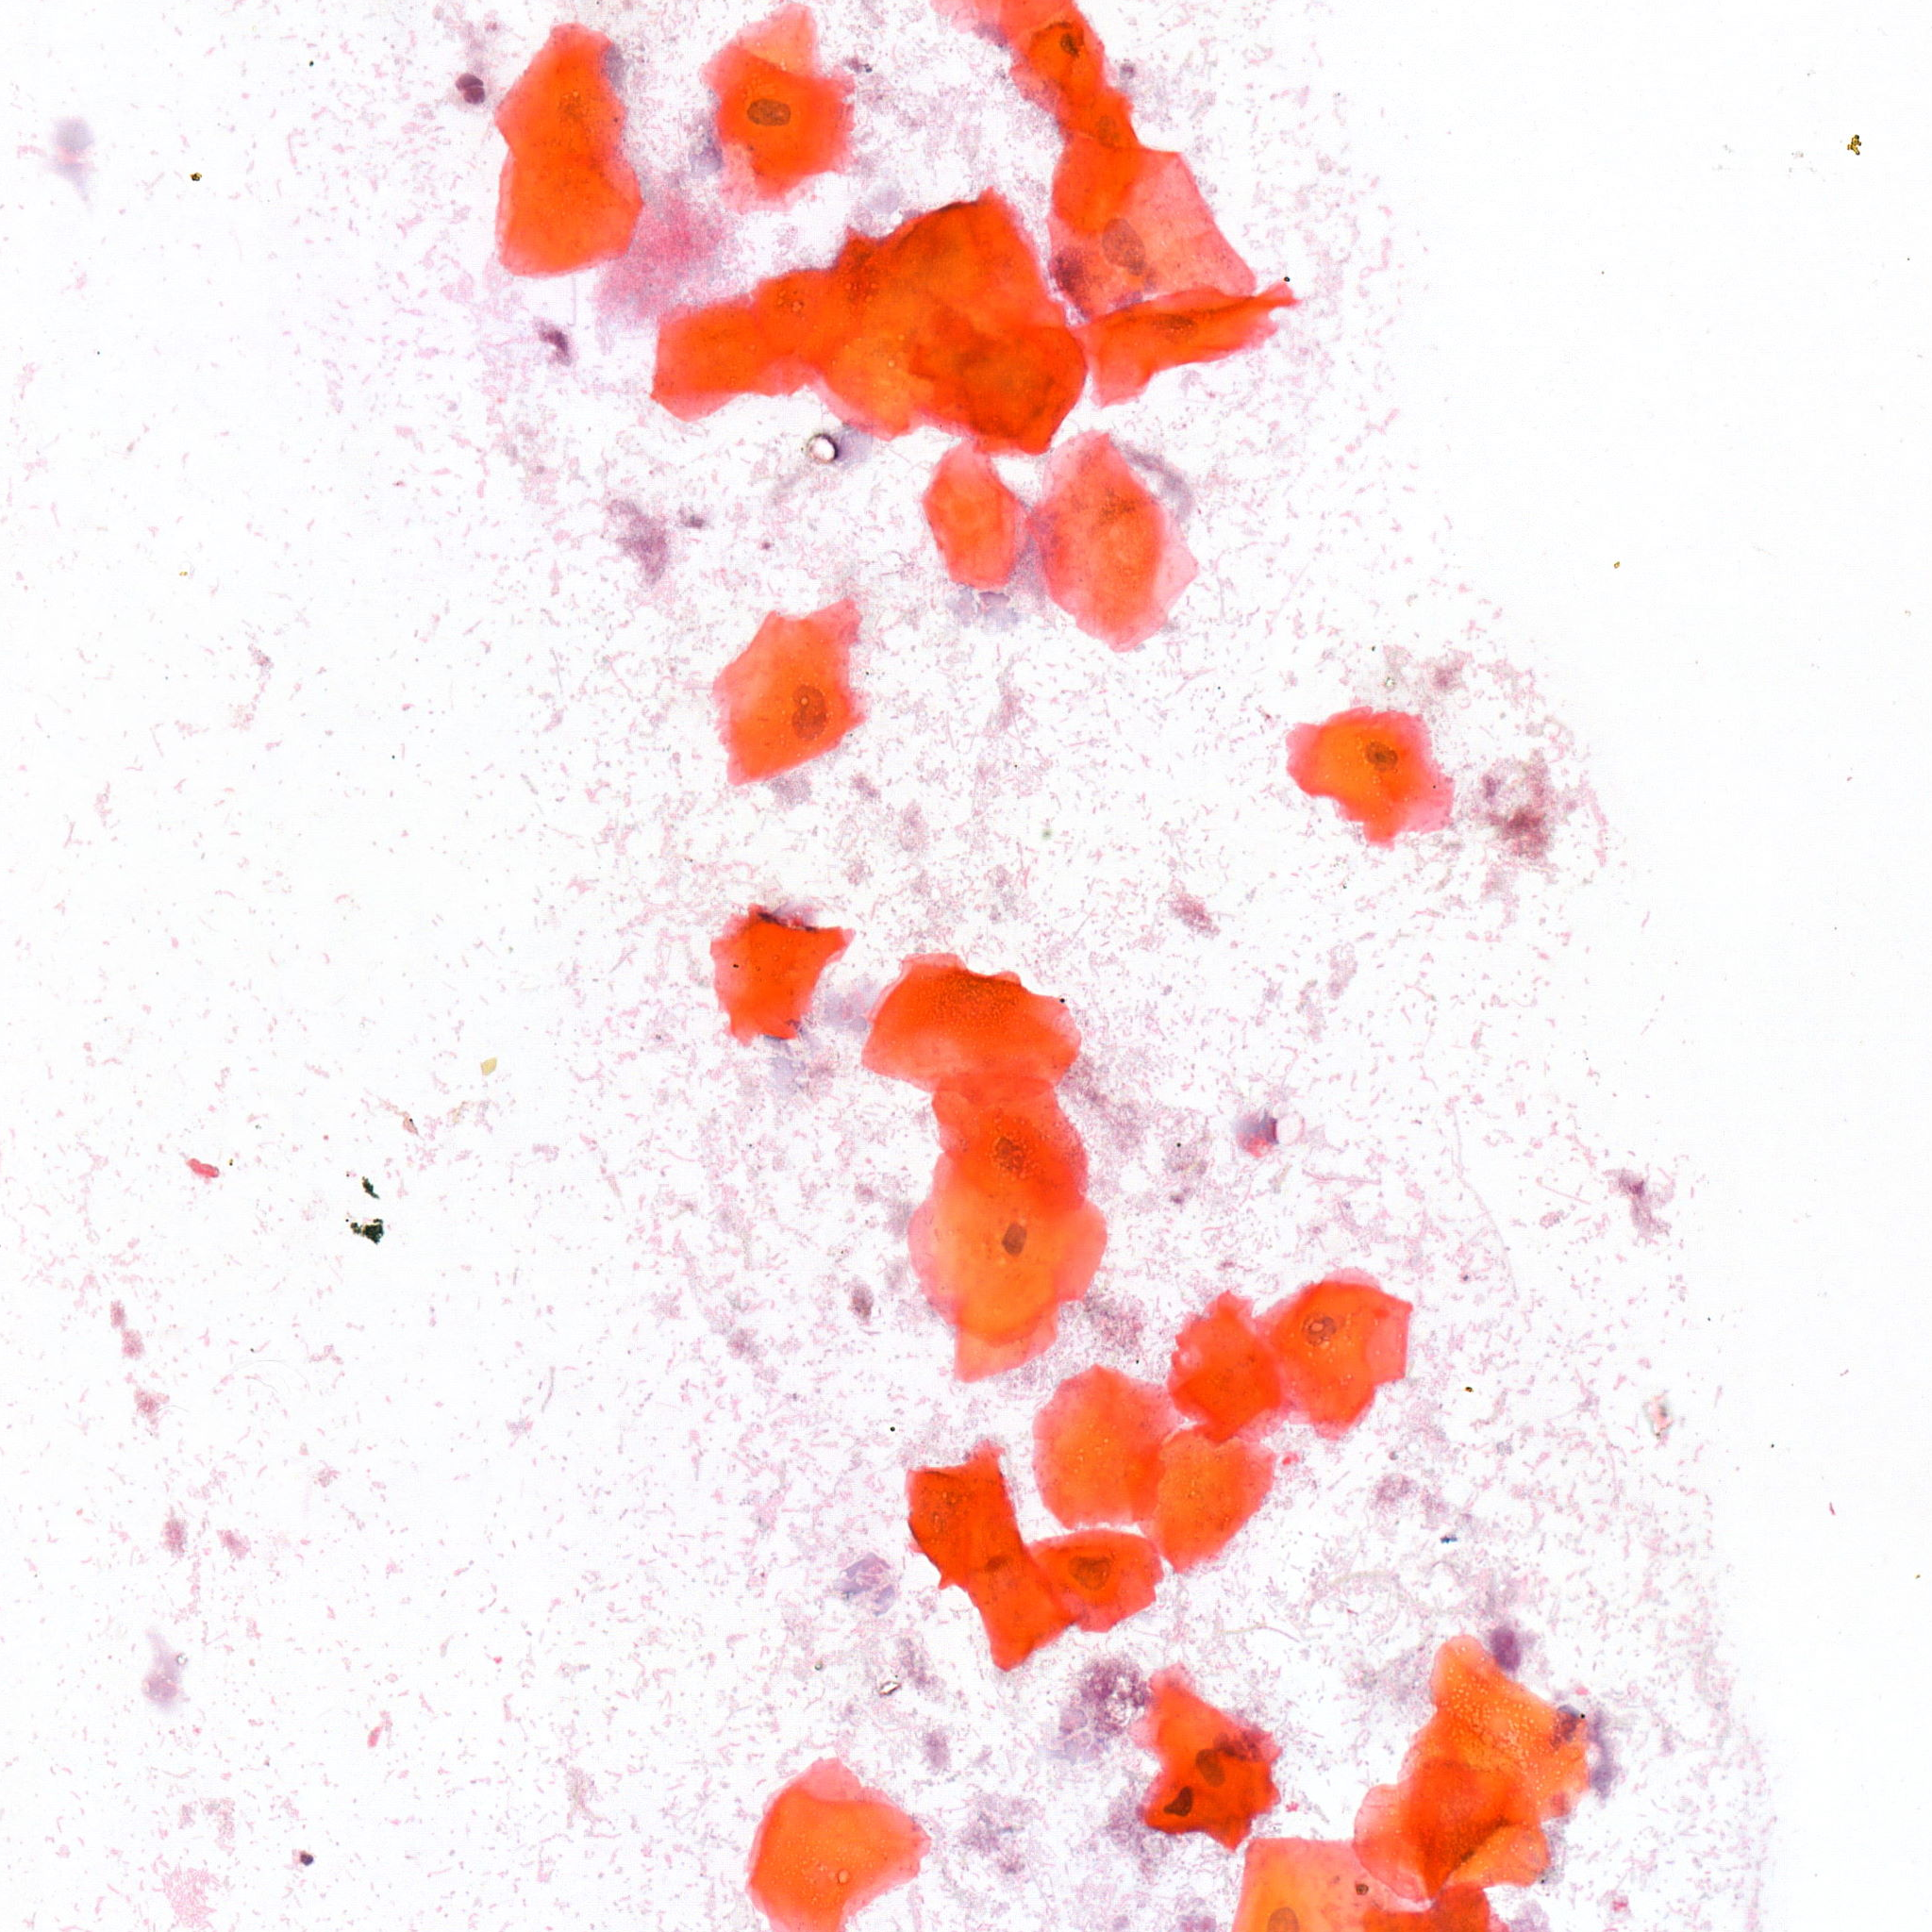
Brush smear from the mouth, Papanicolaou stain.
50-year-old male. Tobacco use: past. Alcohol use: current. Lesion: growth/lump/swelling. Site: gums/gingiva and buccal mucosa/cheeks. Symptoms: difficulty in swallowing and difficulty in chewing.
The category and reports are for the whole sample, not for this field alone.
The sample was graded category I on a scale from I to IV: benign squamous cells without atypia.
Original report on the patient: Focal dense lymphocytic infiltrate with fibrosis.
Later read of this slide: Normal, cluster.
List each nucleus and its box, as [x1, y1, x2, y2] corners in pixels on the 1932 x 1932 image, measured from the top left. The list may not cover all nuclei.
Nuclei: [746, 97, 791, 128]; [1093, 114, 1122, 149]; [1099, 217, 1148, 276]; [790, 687, 828, 738]; [1363, 740, 1398, 774]; [993, 1139, 1023, 1174]; [1003, 1224, 1026, 1256]; [1304, 1311, 1338, 1347]; [1069, 1557, 1113, 1590]; [1195, 1747, 1224, 1788]; [1164, 1788, 1191, 1814]; [1268, 1907, 1299, 1932]